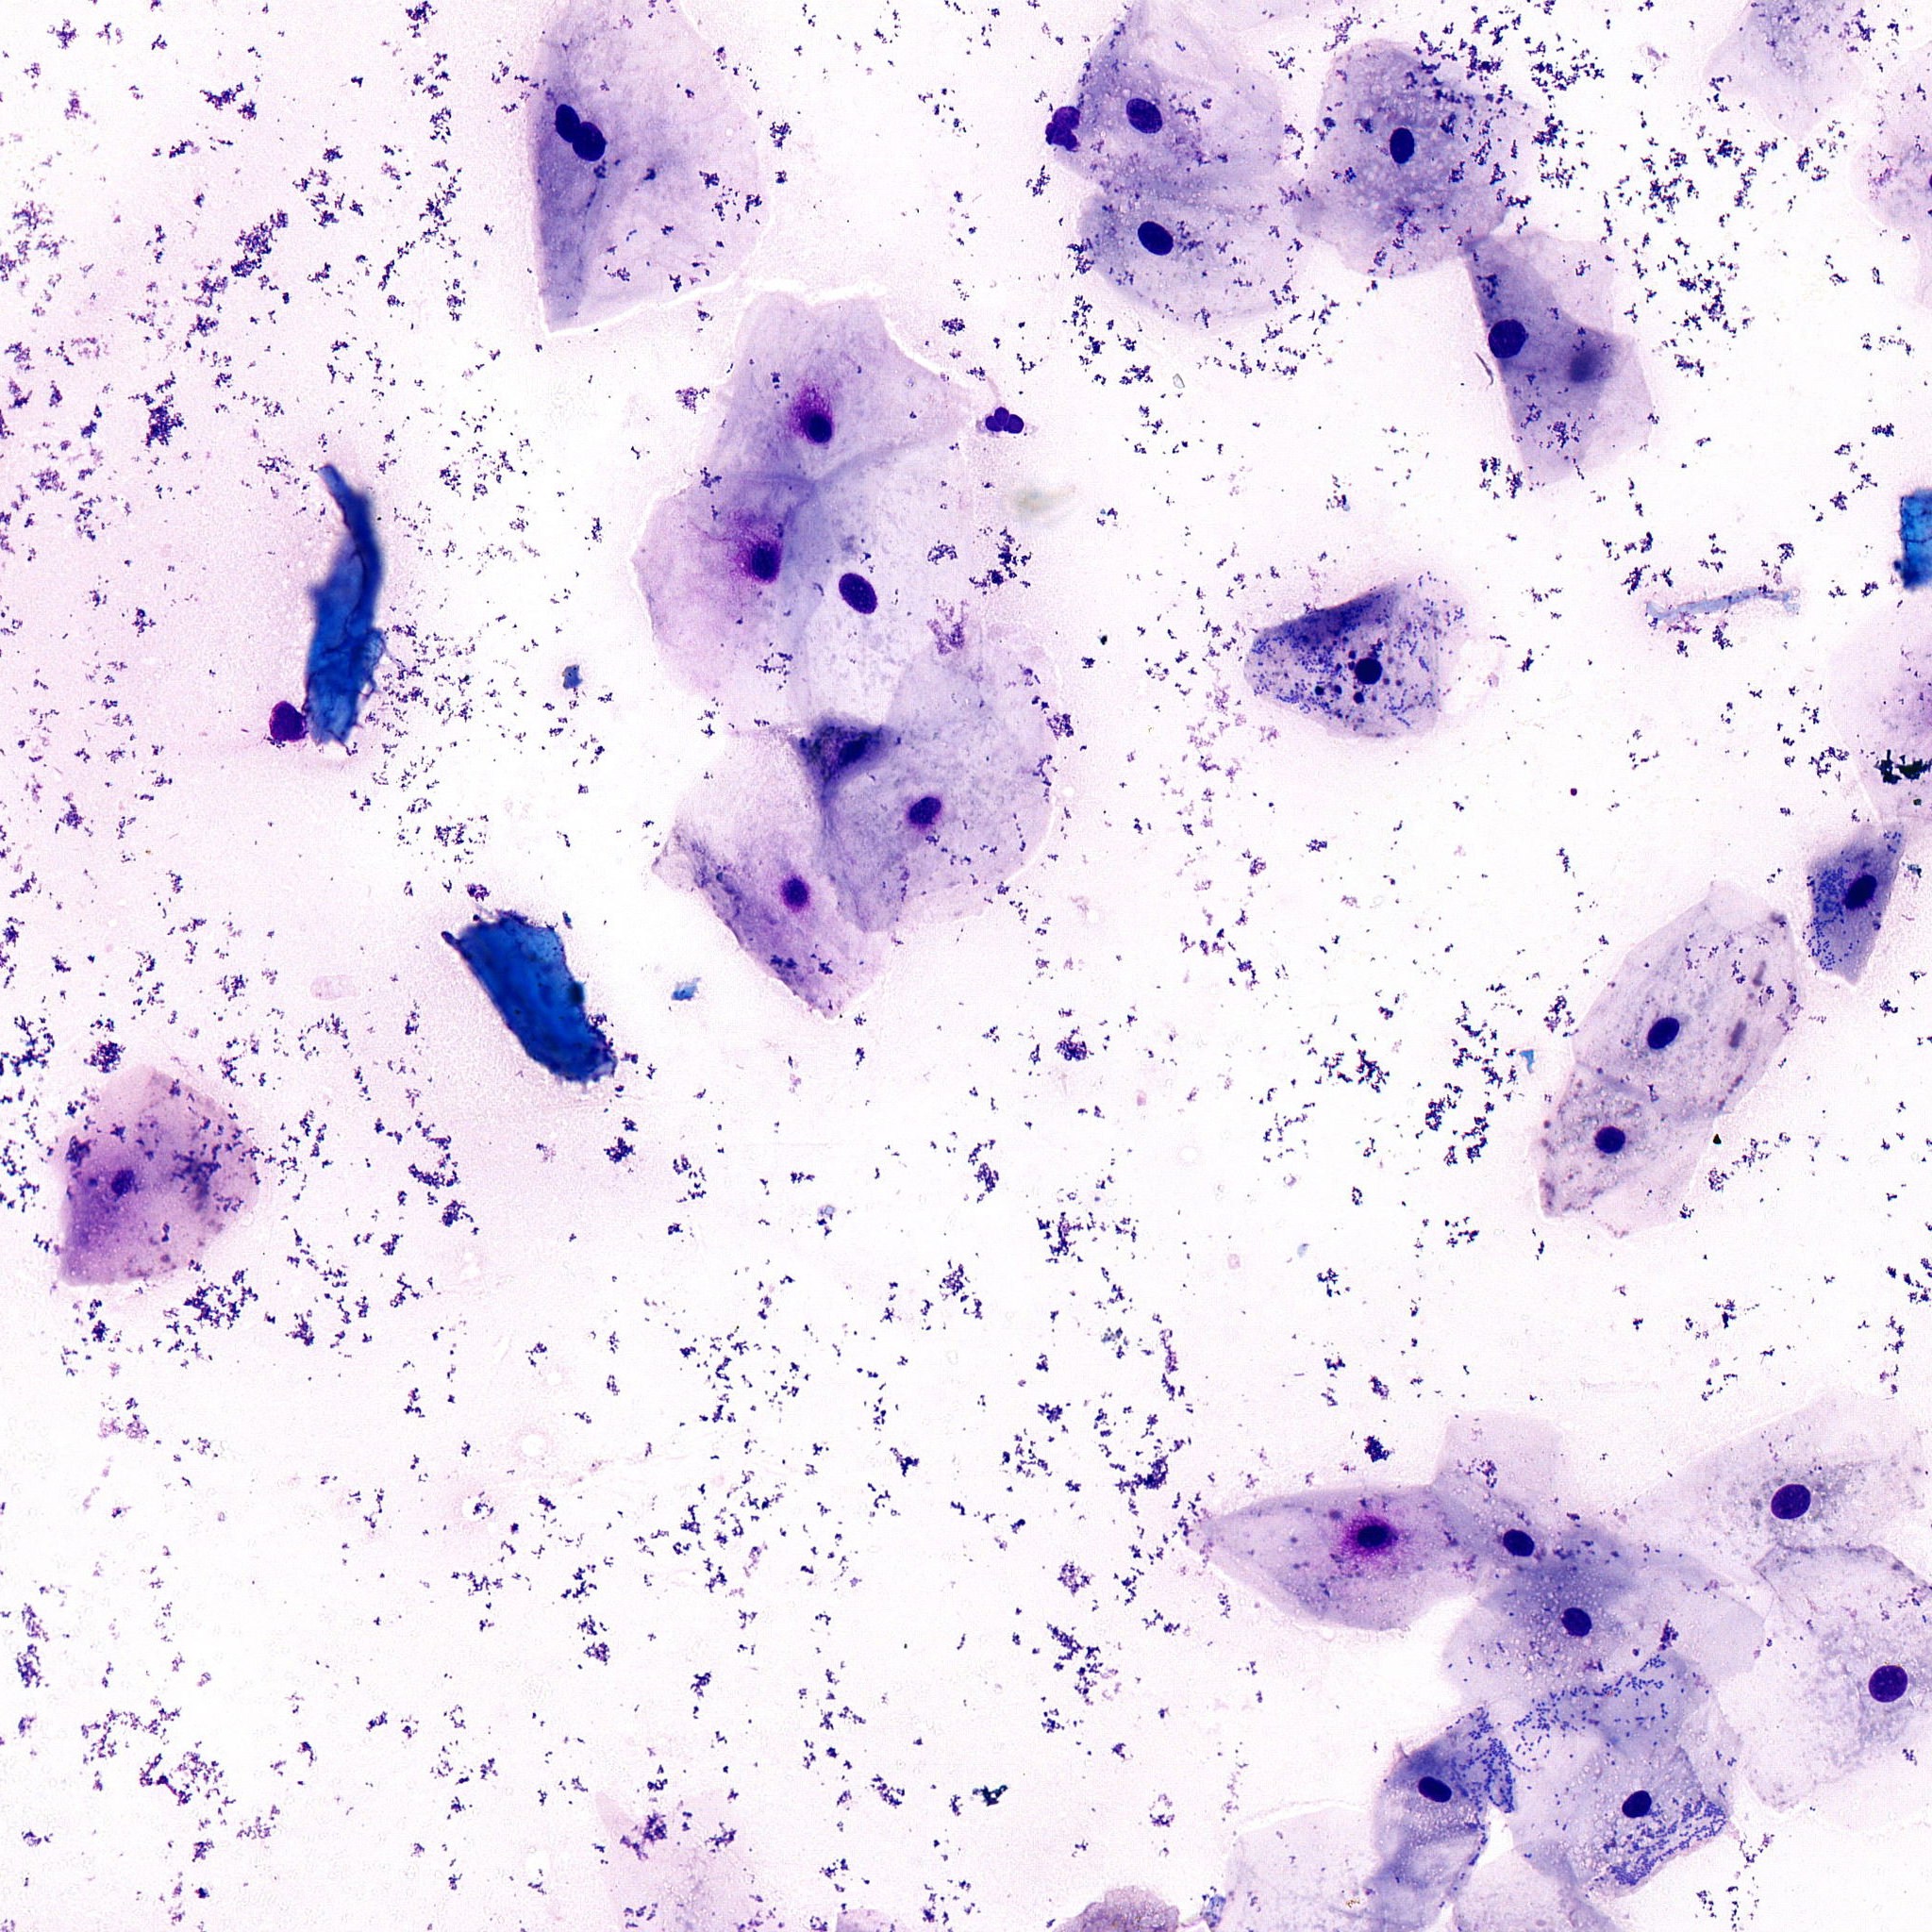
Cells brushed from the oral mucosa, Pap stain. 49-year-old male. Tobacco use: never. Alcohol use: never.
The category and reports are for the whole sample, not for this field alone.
Sample category I (scale I to IV): benign squamous cells without atypia.
Original report on the patient: Normal.
Later read of this slide: NILM.
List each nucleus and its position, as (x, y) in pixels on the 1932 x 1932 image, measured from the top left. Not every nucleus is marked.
Nuclei: (1145, 117); (567, 124); (590, 142); (1401, 146); (1156, 237); (1507, 339); (818, 426); (765, 562); (858, 593); (1369, 671); (925, 811); (1859, 891); (796, 895); (1663, 1033); (1610, 1140); (122, 1182); (1790, 1502); (1373, 1537); (1518, 1543); (1576, 1621); (1888, 1684); (1434, 1789); (1637, 1804)